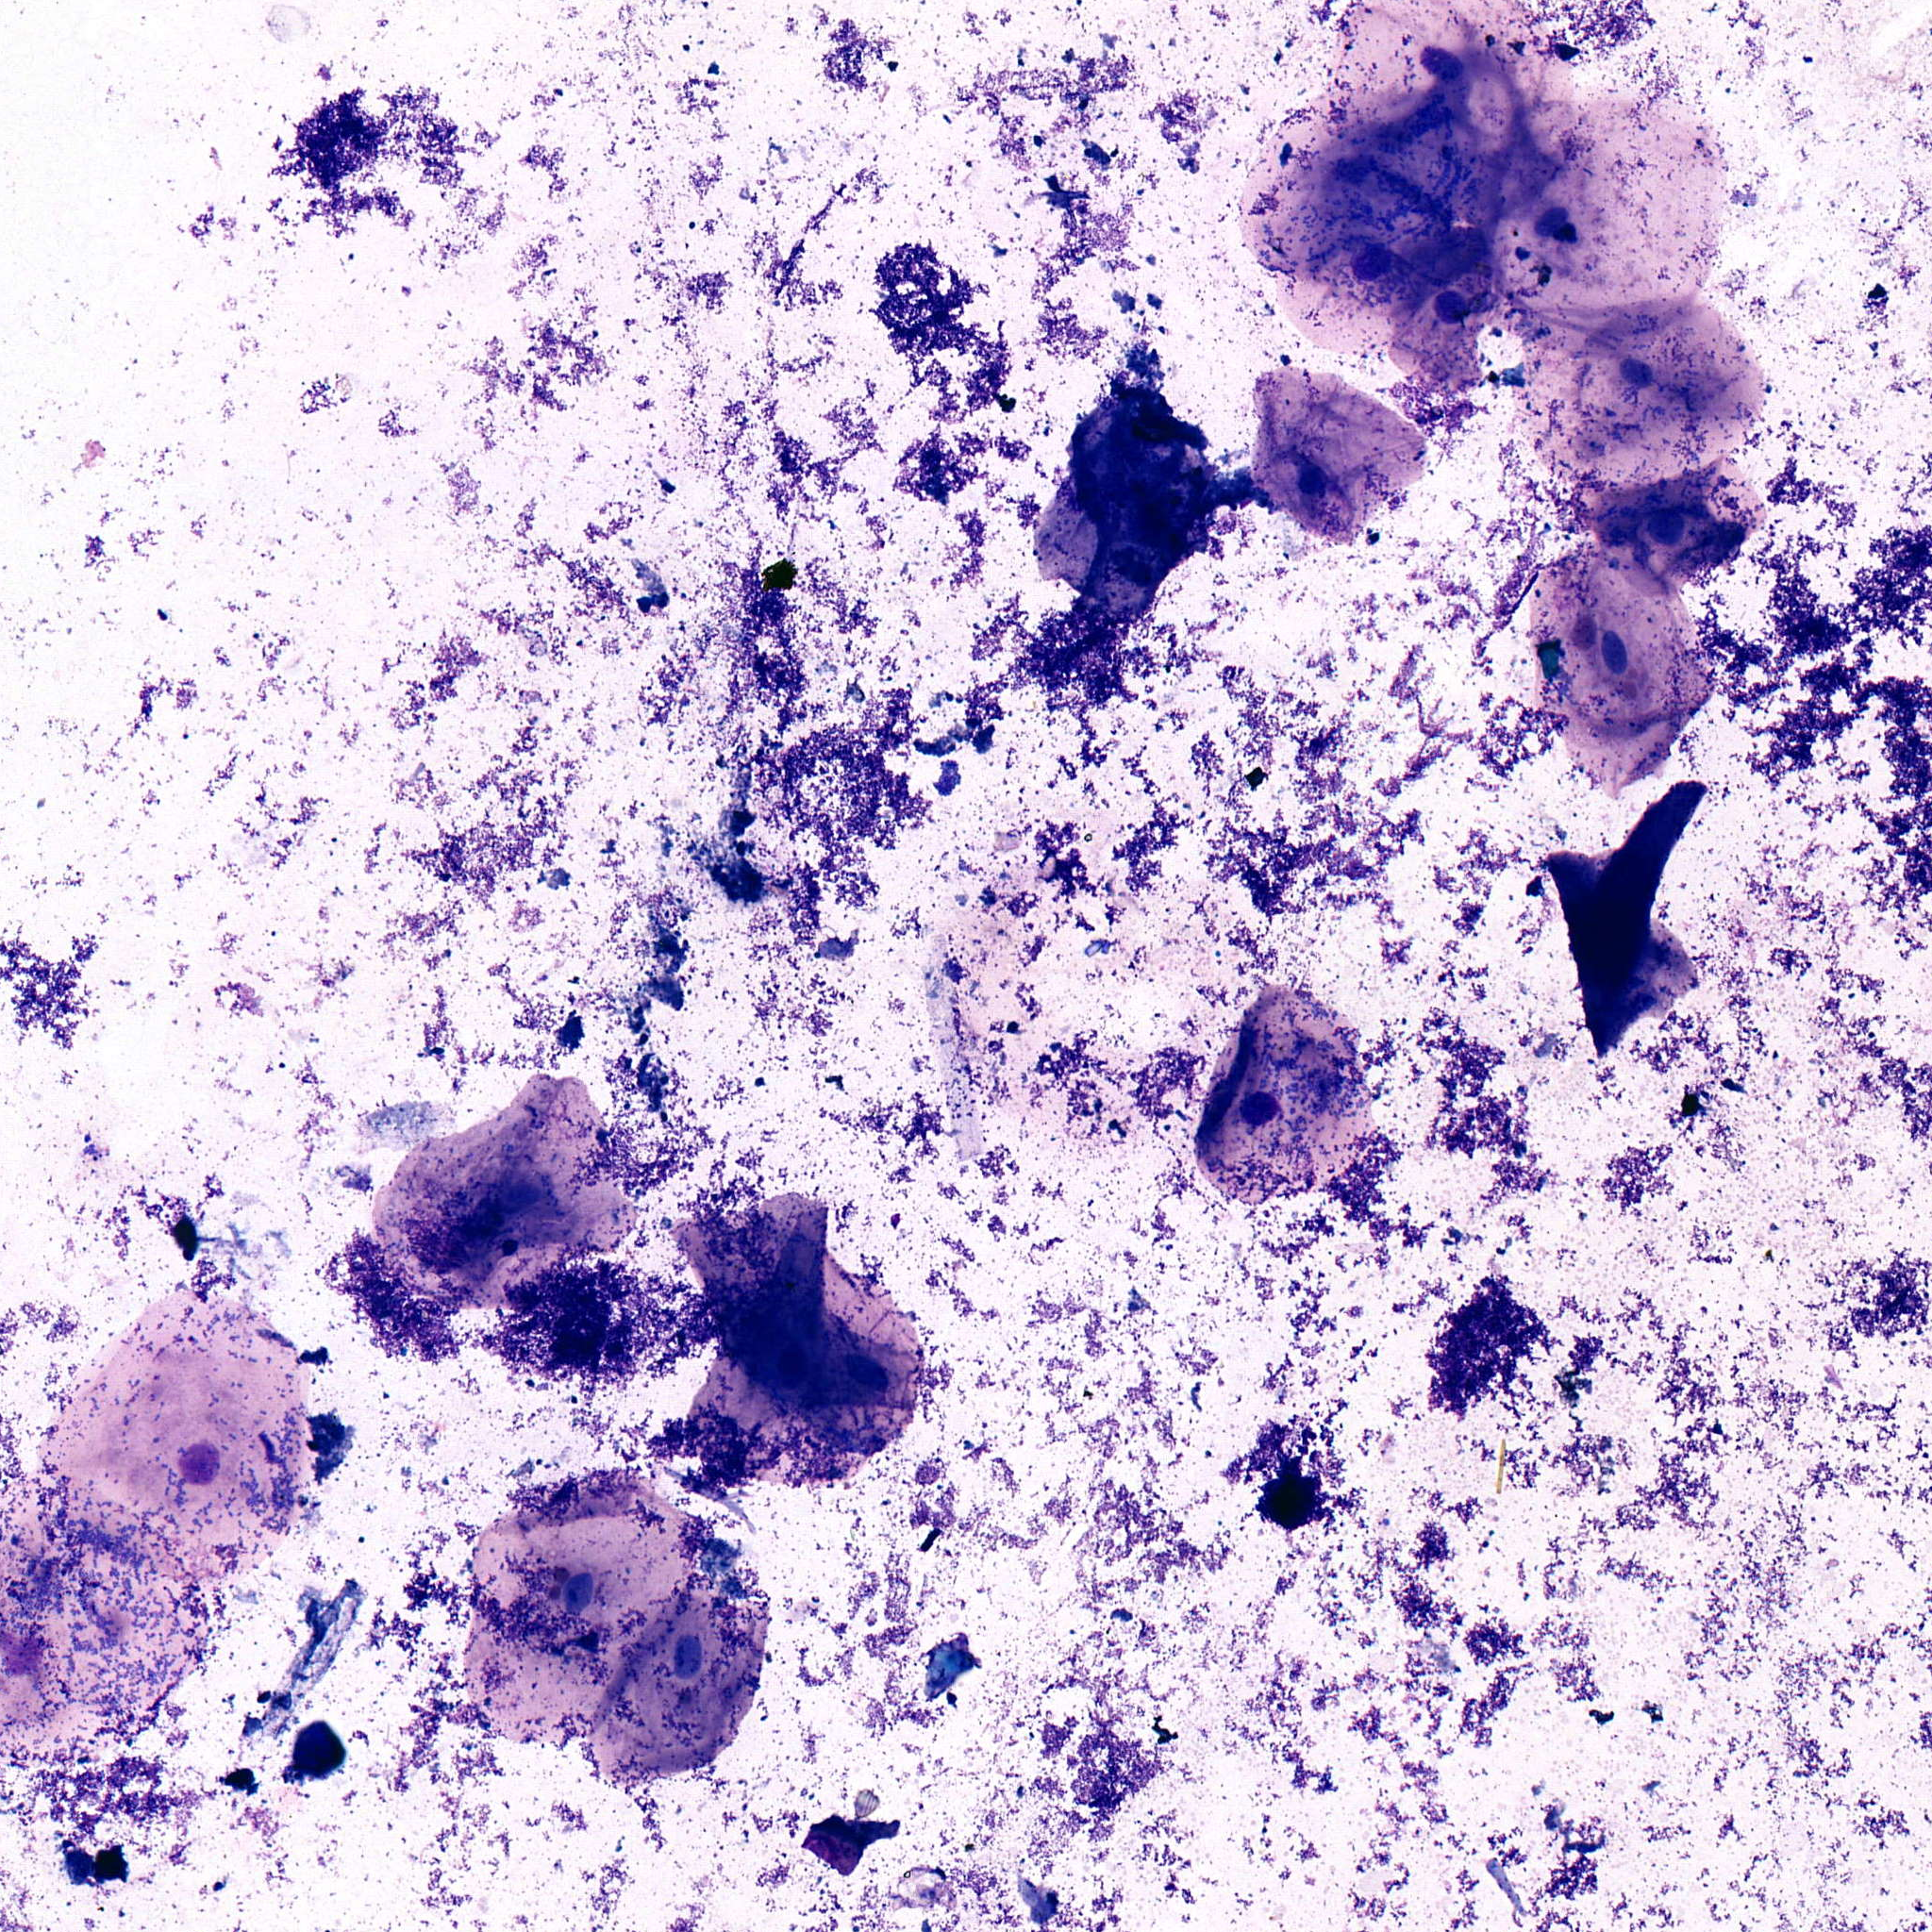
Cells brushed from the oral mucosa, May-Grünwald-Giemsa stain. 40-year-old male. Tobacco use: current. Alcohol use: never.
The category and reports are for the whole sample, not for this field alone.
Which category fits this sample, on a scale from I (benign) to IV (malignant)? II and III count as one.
Category I: normal or benign squamous epithelial cells, no cytological atypia.
Patient's initial cytology report: Normal.
Review of this slide: NILM.
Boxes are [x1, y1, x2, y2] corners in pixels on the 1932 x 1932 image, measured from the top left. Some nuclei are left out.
Nuclei: [1421, 46, 1462, 80]; [1536, 208, 1570, 236]; [1351, 249, 1388, 281]; [1433, 291, 1467, 324]; [1619, 358, 1654, 390]; [1297, 465, 1325, 493]; [1648, 508, 1683, 544]; [1570, 610, 1598, 651]; [1601, 631, 1626, 673]; [1241, 1091, 1279, 1124]; [178, 1442, 220, 1483]; [563, 1573, 592, 1614]; [674, 1636, 703, 1678]; [5, 1639, 42, 1676]